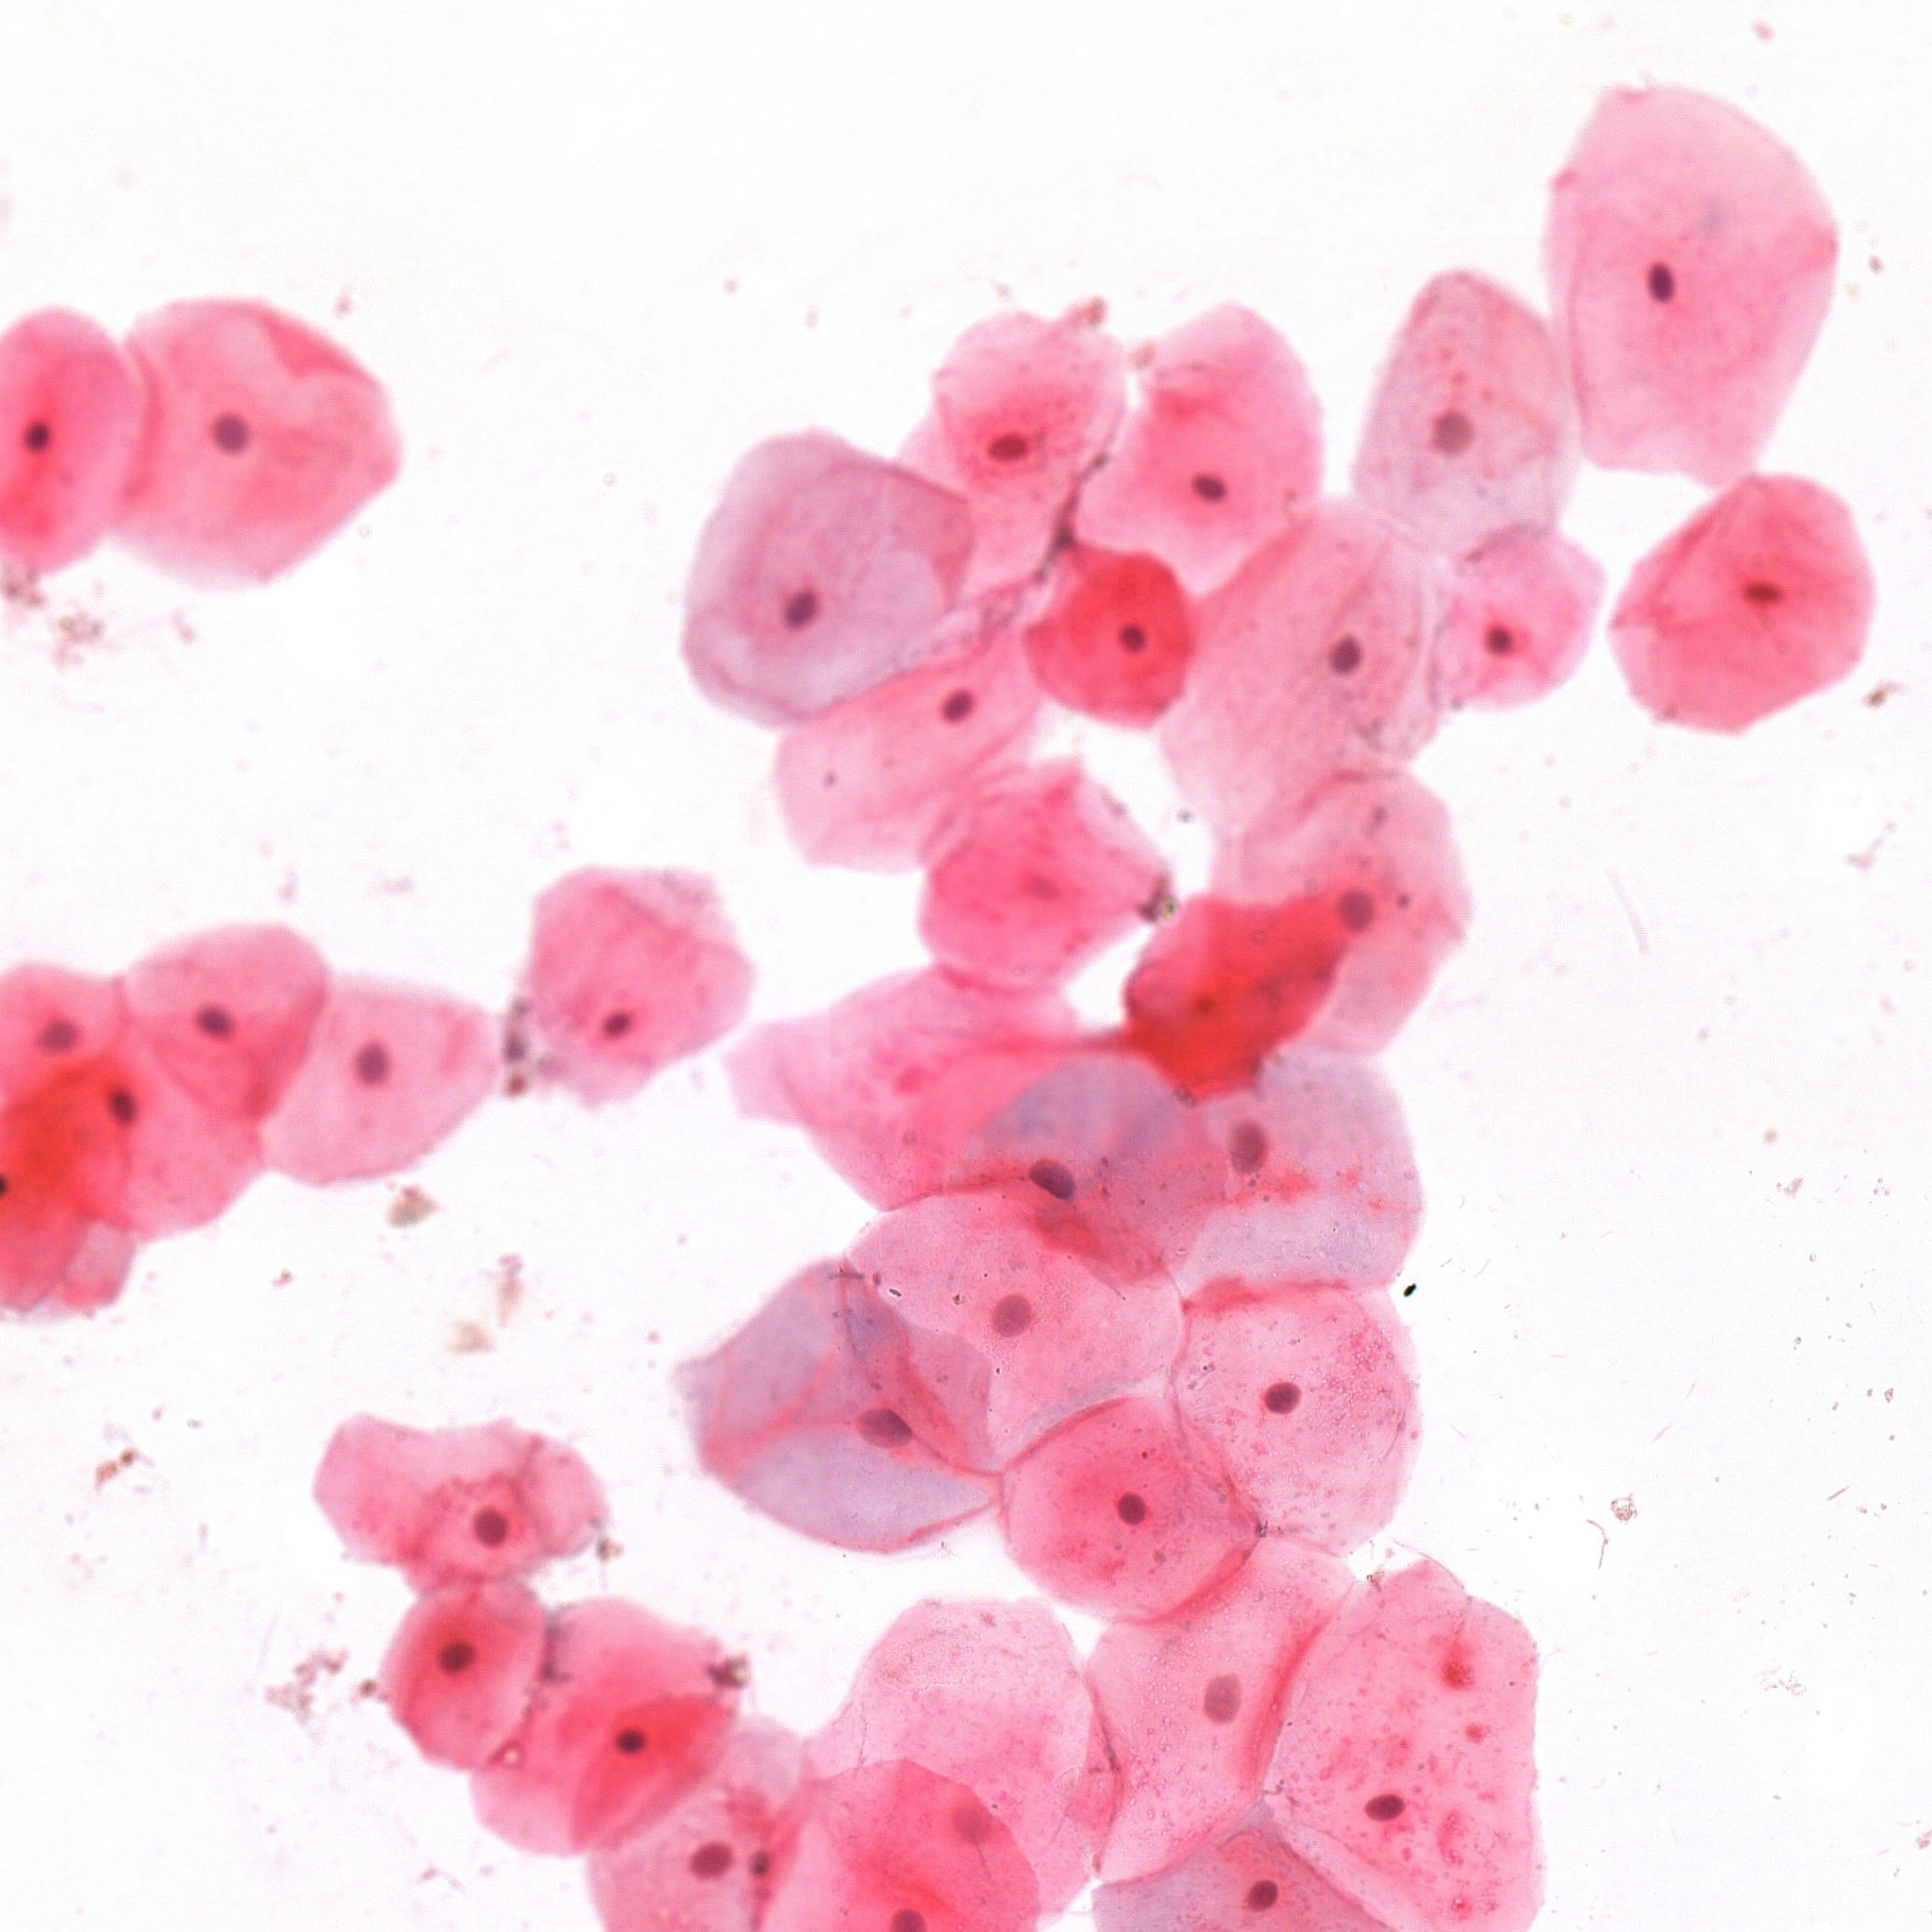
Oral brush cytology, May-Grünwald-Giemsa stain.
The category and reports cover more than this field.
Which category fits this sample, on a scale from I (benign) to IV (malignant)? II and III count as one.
Category I: benign squamous cells without atypia.
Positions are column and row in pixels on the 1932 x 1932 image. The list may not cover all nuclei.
Nuclei: column 1661, row 282; column 229, row 434; column 1451, row 434; column 35, row 435; column 1008, row 448; column 1210, row 488; column 1763, row 592; column 801, row 608; column 1133, row 637; column 1499, row 640; column 1346, row 654; column 956, row 706; column 1355, row 911; column 216, row 1022; column 616, row 1023; column 58, row 1035; column 372, row 1066; column 122, row 1106; column 1249, row 1146; column 1051, row 1180; column 1012, row 1317; column 1283, row 1399; column 885, row 1429; column 1131, row 1509; column 491, row 1530; column 458, row 1657; column 1457, row 1677; column 1223, row 1700; column 632, row 1740; column 1384, row 1808; column 975, row 1824; column 713, row 1861; column 761, row 1862; column 1261, row 1897; column 908, row 1921
Original report on the patient: Normal.
Later read of this slide: NILM.